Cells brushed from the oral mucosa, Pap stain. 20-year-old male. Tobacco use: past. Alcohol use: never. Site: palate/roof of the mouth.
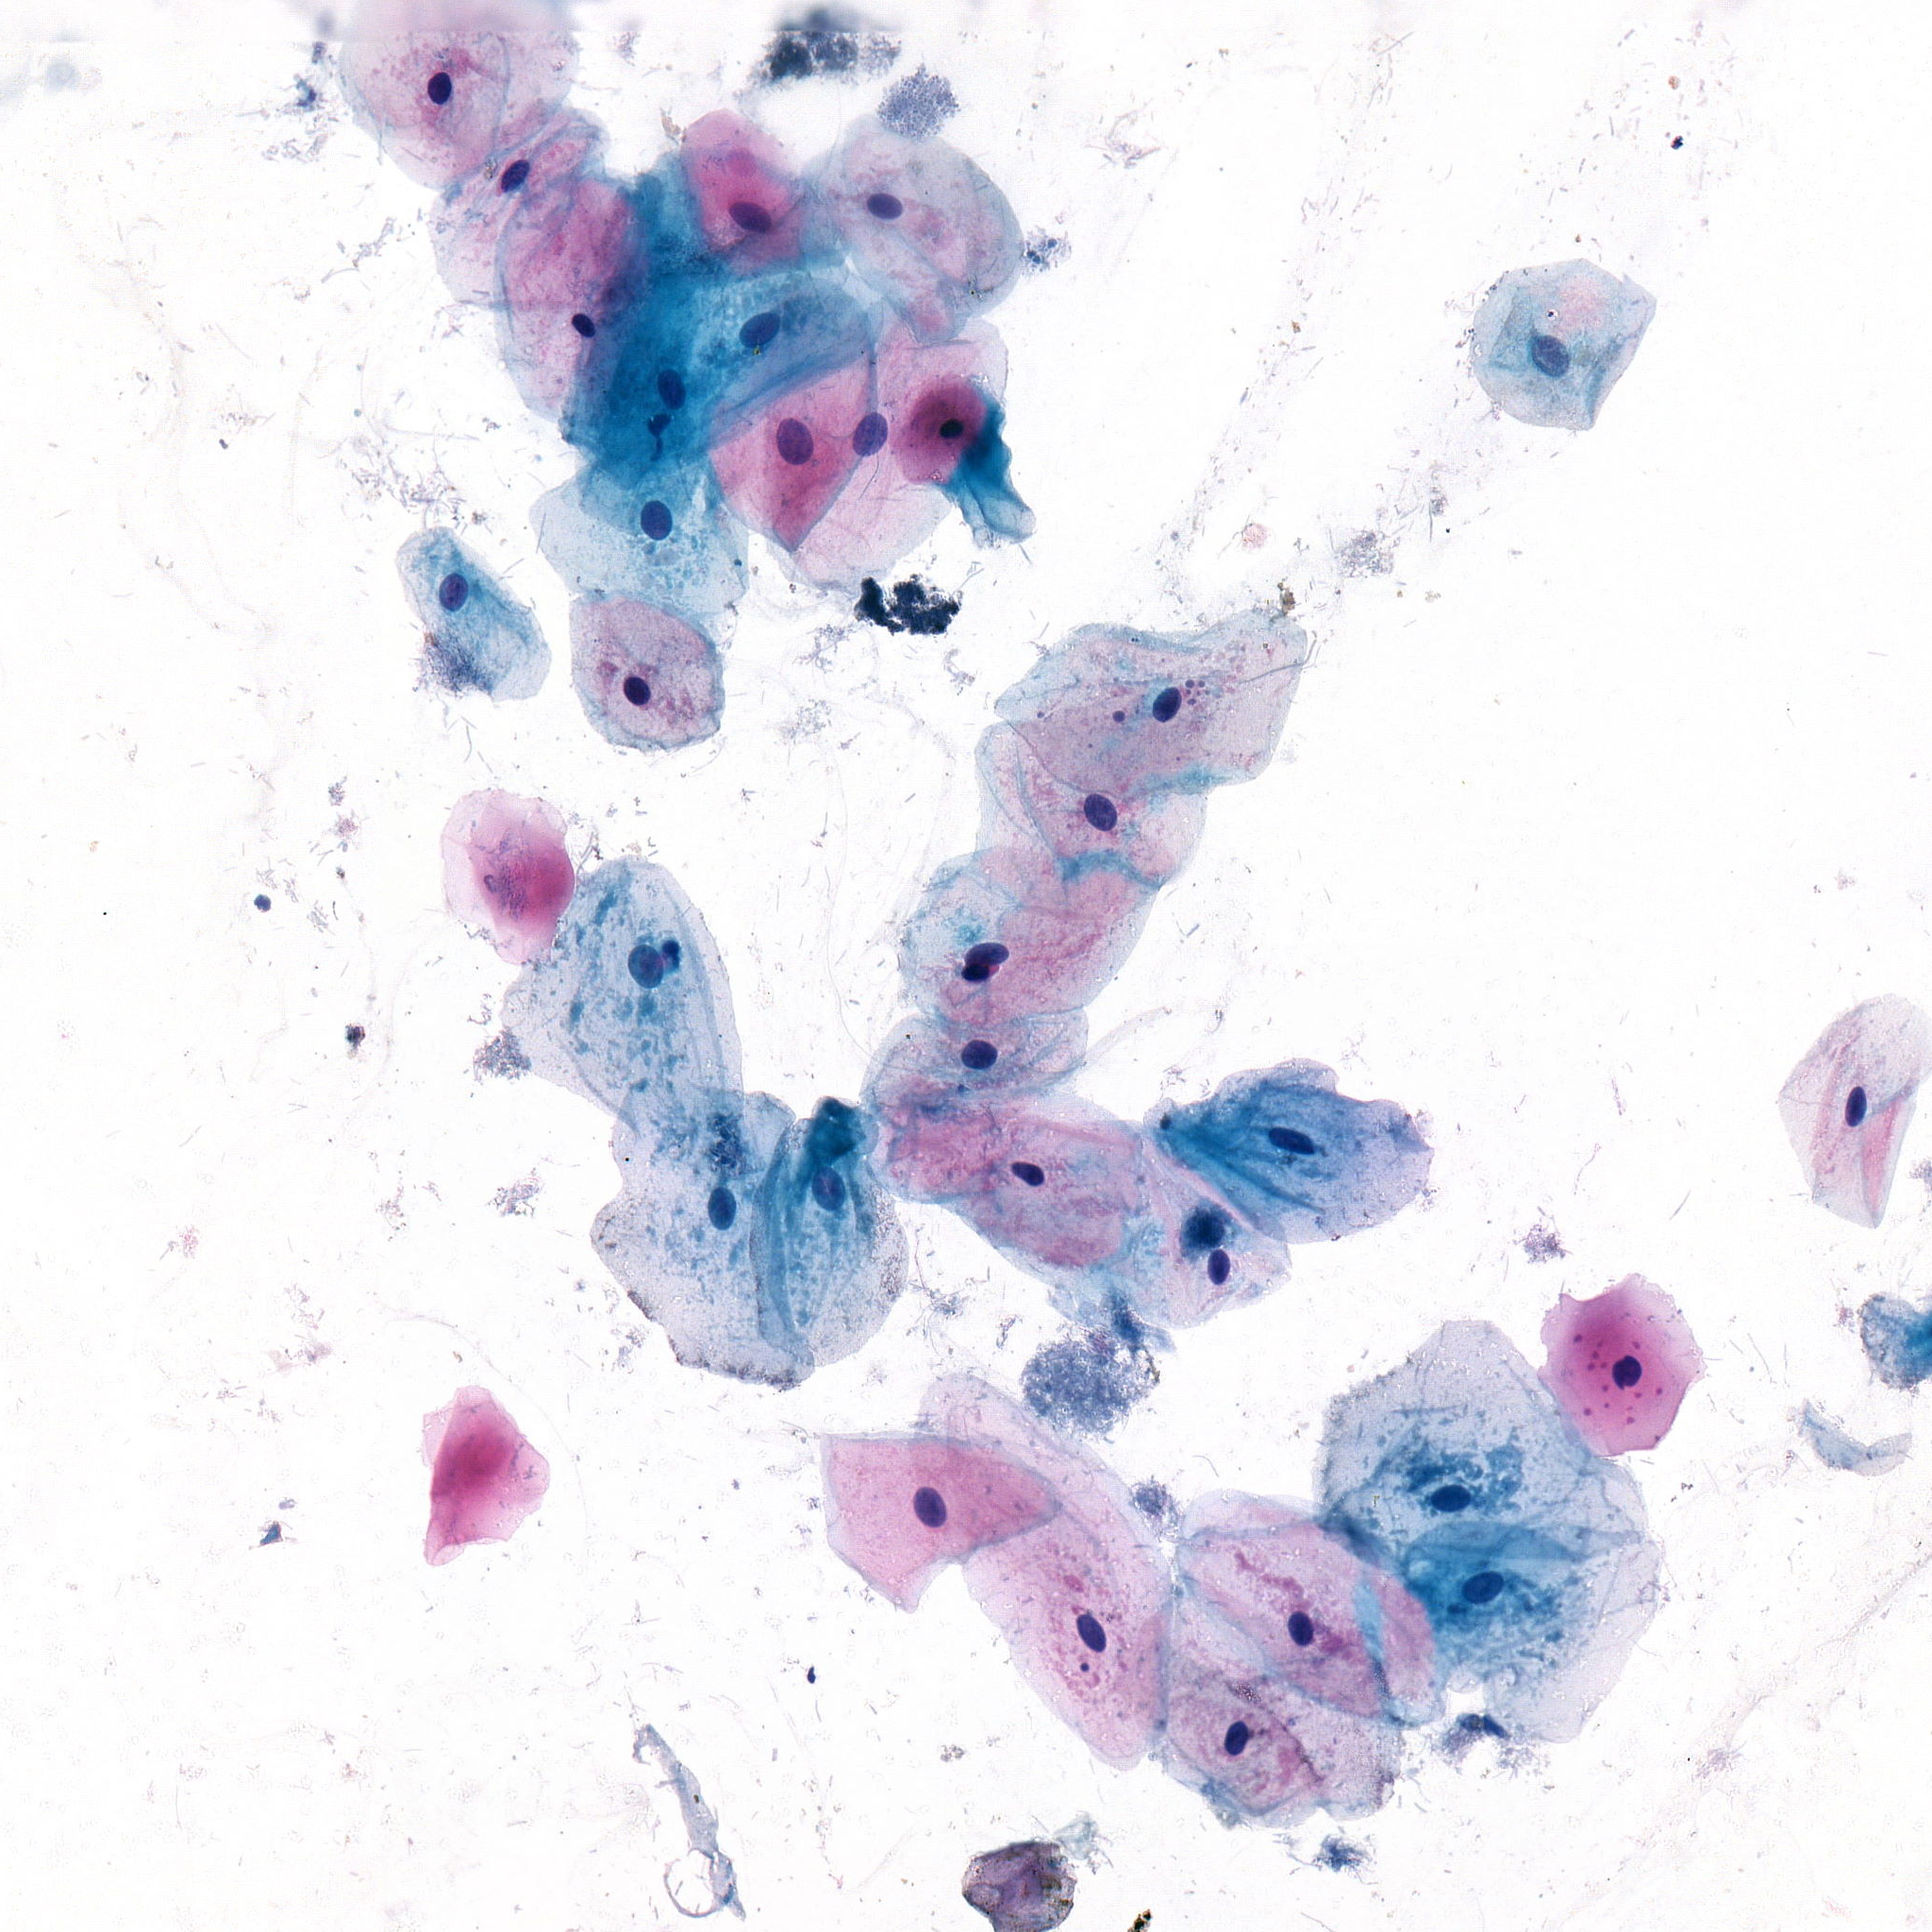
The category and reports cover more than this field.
Sample category I (scale I to IV): normal or benign squamous epithelial cells, no cytological atypia.
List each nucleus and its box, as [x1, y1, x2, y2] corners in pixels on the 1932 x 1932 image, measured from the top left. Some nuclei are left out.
Nuclei: [427, 71, 451, 102]; [501, 158, 528, 192]; [865, 192, 901, 220]; [728, 201, 773, 233]; [572, 314, 595, 337]; [739, 310, 779, 350]; [1529, 334, 1569, 377]; [656, 370, 684, 408]; [940, 420, 964, 438]; [851, 412, 887, 456]; [774, 417, 812, 463]; [641, 500, 673, 541]; [440, 573, 469, 609]; [624, 677, 648, 706]; [1153, 686, 1179, 722]; [1082, 793, 1116, 830]; [961, 943, 1008, 981]; [626, 944, 665, 988]; [960, 1041, 997, 1070]; [1845, 1086, 1867, 1125]; [1269, 1128, 1316, 1156]; [1011, 1161, 1044, 1187]; [813, 1169, 846, 1208]; [708, 1188, 737, 1230]; [1207, 1250, 1229, 1284]; [1613, 1357, 1641, 1390]; [1431, 1483, 1470, 1512]; [909, 1486, 946, 1526]; [1460, 1571, 1503, 1603]; [1288, 1611, 1314, 1644]; [1076, 1611, 1106, 1651]; [1225, 1723, 1248, 1755]
Patient's initial cytology report: Normal.
Review of this slide: NILM.